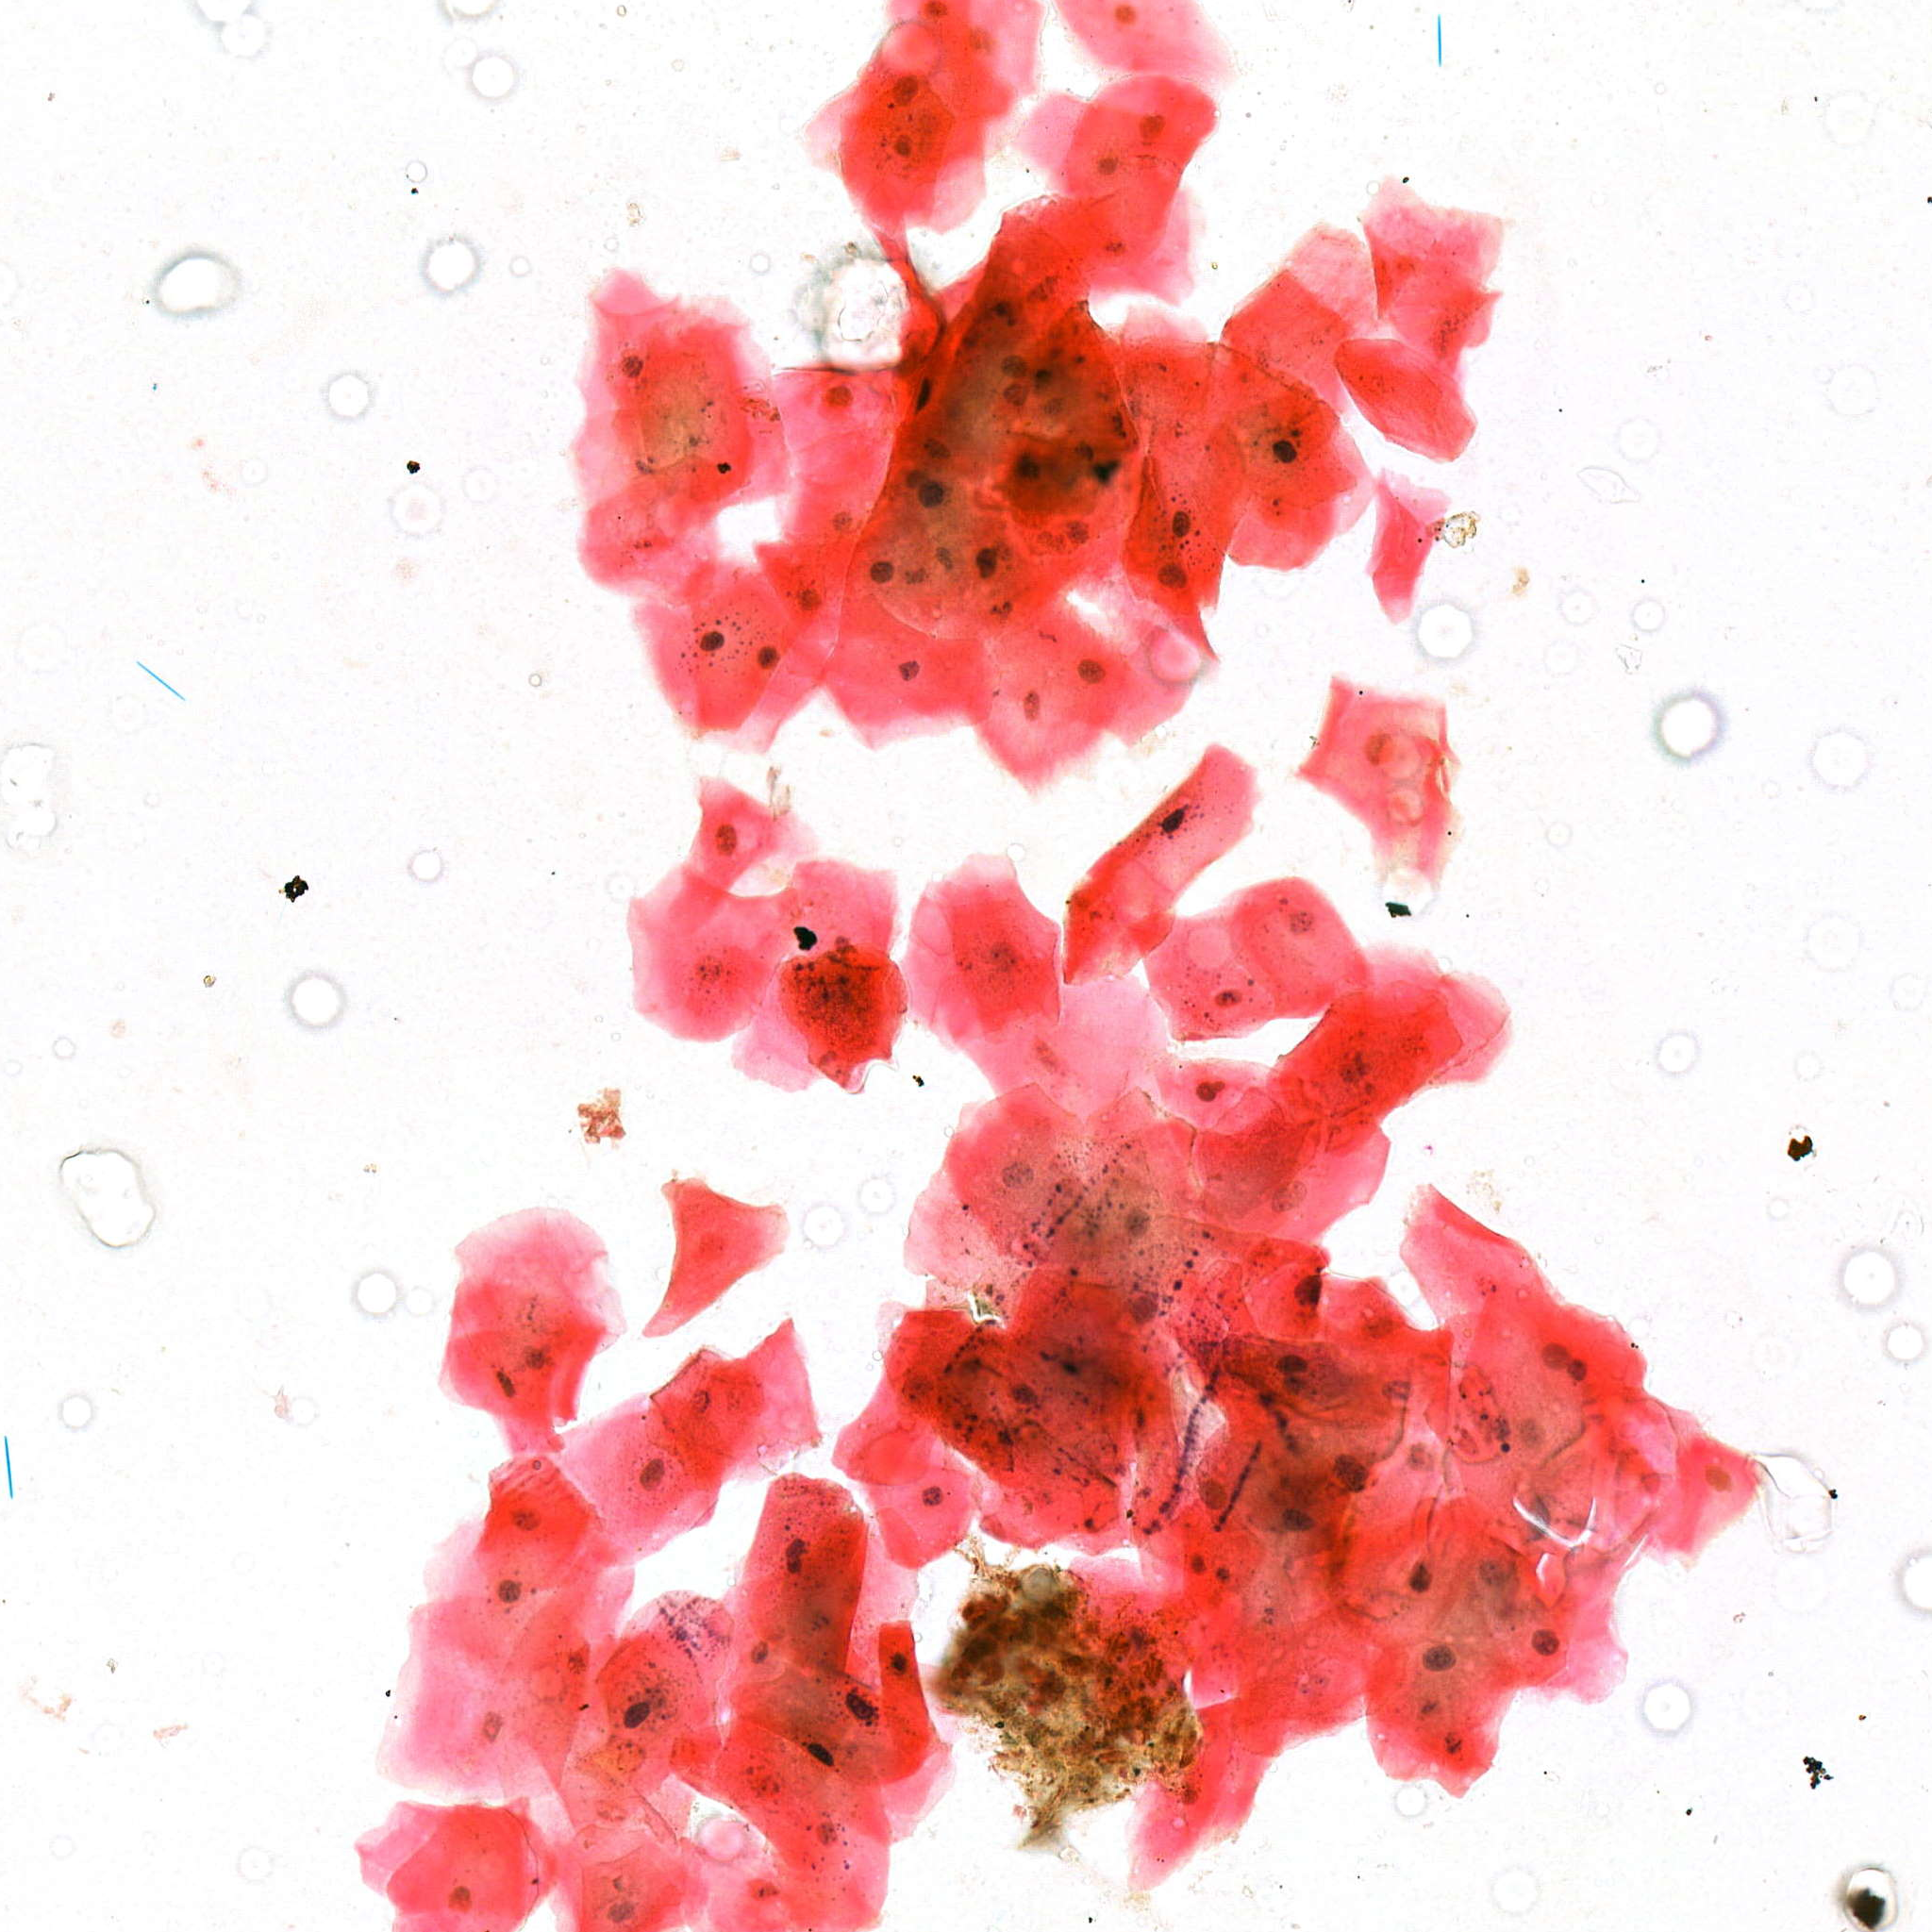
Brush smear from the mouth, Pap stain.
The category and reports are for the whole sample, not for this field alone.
Sample category I (scale I to IV): normal or benign squamous epithelial cells, no cytological atypia.
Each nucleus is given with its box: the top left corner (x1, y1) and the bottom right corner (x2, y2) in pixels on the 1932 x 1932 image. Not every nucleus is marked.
Nuclei: x1=891, y1=75, x2=924, y2=106; x1=1139, y1=115, x2=1166, y2=139; x1=894, y1=135, x2=912, y2=157; x1=622, y1=356, x2=643, y2=377; x1=1002, y1=354, x2=1028, y2=379; x1=1003, y1=384, x2=1028, y2=406; x1=826, y1=385, x2=852, y2=408; x1=1272, y1=441, x2=1296, y2=463; x1=917, y1=480, x2=946, y2=508; x1=1172, y1=510, x2=1192, y2=537; x1=974, y1=546, x2=998, y2=579; x1=869, y1=560, x2=894, y2=583; x1=1157, y1=561, x2=1188, y2=588; x1=803, y1=587, x2=823, y2=610; x1=699, y1=630, x2=724, y2=653; x1=756, y1=646, x2=779, y2=671; x1=899, y1=661, x2=918, y2=680; x1=1077, y1=658, x2=1106, y2=684; x1=1024, y1=691, x2=1040, y2=720; x1=1159, y1=807, x2=1187, y2=834; x1=718, y1=825, x2=736, y2=854; x1=1216, y1=990, x2=1241, y2=1007; x1=1197, y1=1081, x2=1224, y2=1102; x1=1126, y1=1209, x2=1150, y2=1239; x1=1131, y1=1296, x2=1156, y2=1323; x1=1541, y1=1344, x2=1572, y2=1369; x1=524, y1=1345, x2=544, y2=1370; x1=1276, y1=1355, x2=1308, y2=1373; x1=495, y1=1372, x2=516, y2=1399; x1=1337, y1=1455, x2=1369, y2=1491; x1=639, y1=1458, x2=666, y2=1490; x1=1705, y1=1466, x2=1731, y2=1491; x1=1199, y1=1478, x2=1228, y2=1509; x1=921, y1=1486, x2=941, y2=1506; x1=1281, y1=1507, x2=1314, y2=1531; x1=786, y1=1540, x2=802, y2=1572; x1=1410, y1=1564, x2=1430, y2=1592; x1=496, y1=1578, x2=523, y2=1604; x1=1530, y1=1628, x2=1560, y2=1656; x1=1422, y1=1643, x2=1457, y2=1671; x1=623, y1=1701, x2=651, y2=1727; x1=447, y1=1888, x2=471, y2=1913
First report, for the patient: Normal.
Second report, for this slide: NILM.